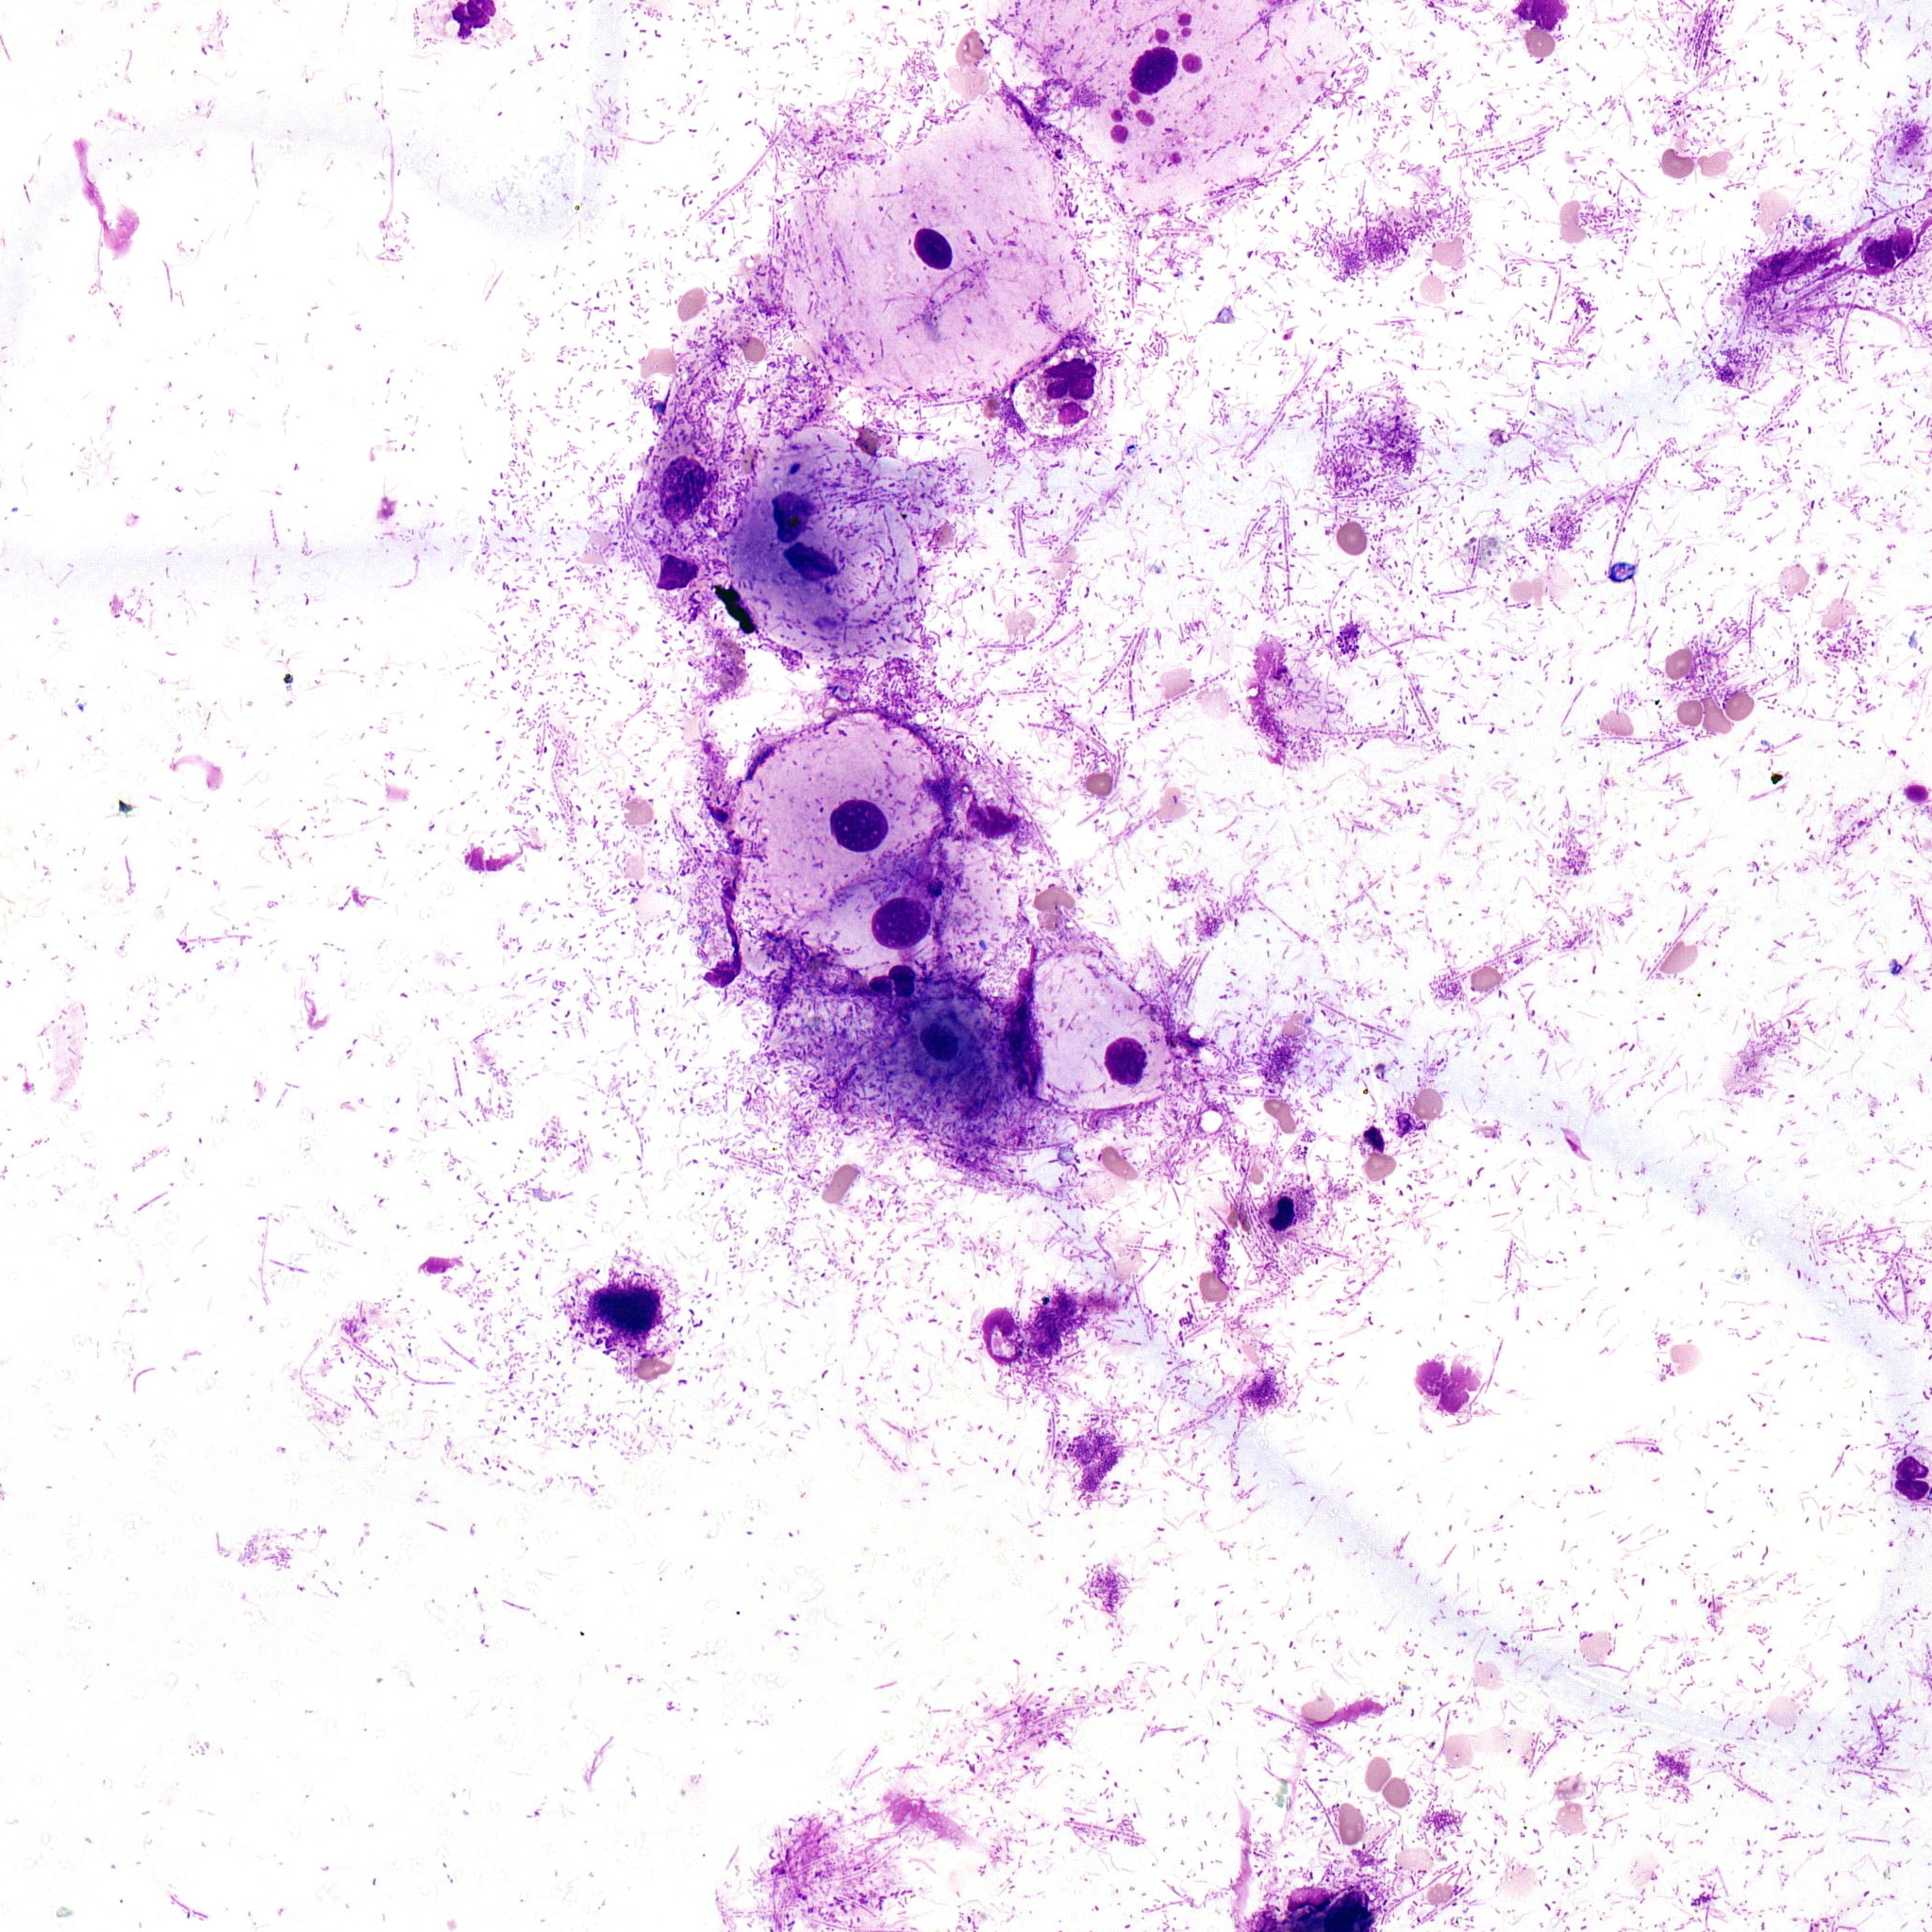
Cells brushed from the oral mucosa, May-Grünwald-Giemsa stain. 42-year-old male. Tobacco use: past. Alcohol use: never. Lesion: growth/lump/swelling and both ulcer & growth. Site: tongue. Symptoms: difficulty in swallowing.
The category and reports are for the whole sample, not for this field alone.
Sample category IV (scale I to IV): malignant cells.
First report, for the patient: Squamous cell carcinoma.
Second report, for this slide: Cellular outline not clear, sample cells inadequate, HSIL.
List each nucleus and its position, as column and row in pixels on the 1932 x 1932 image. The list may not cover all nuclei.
Nuclei: column 1153, row 70; column 933, row 248; column 683, row 491; column 791, row 517; column 809, row 561; column 859, row 825; column 901, row 923; column 940, row 1042; column 1125, row 1061